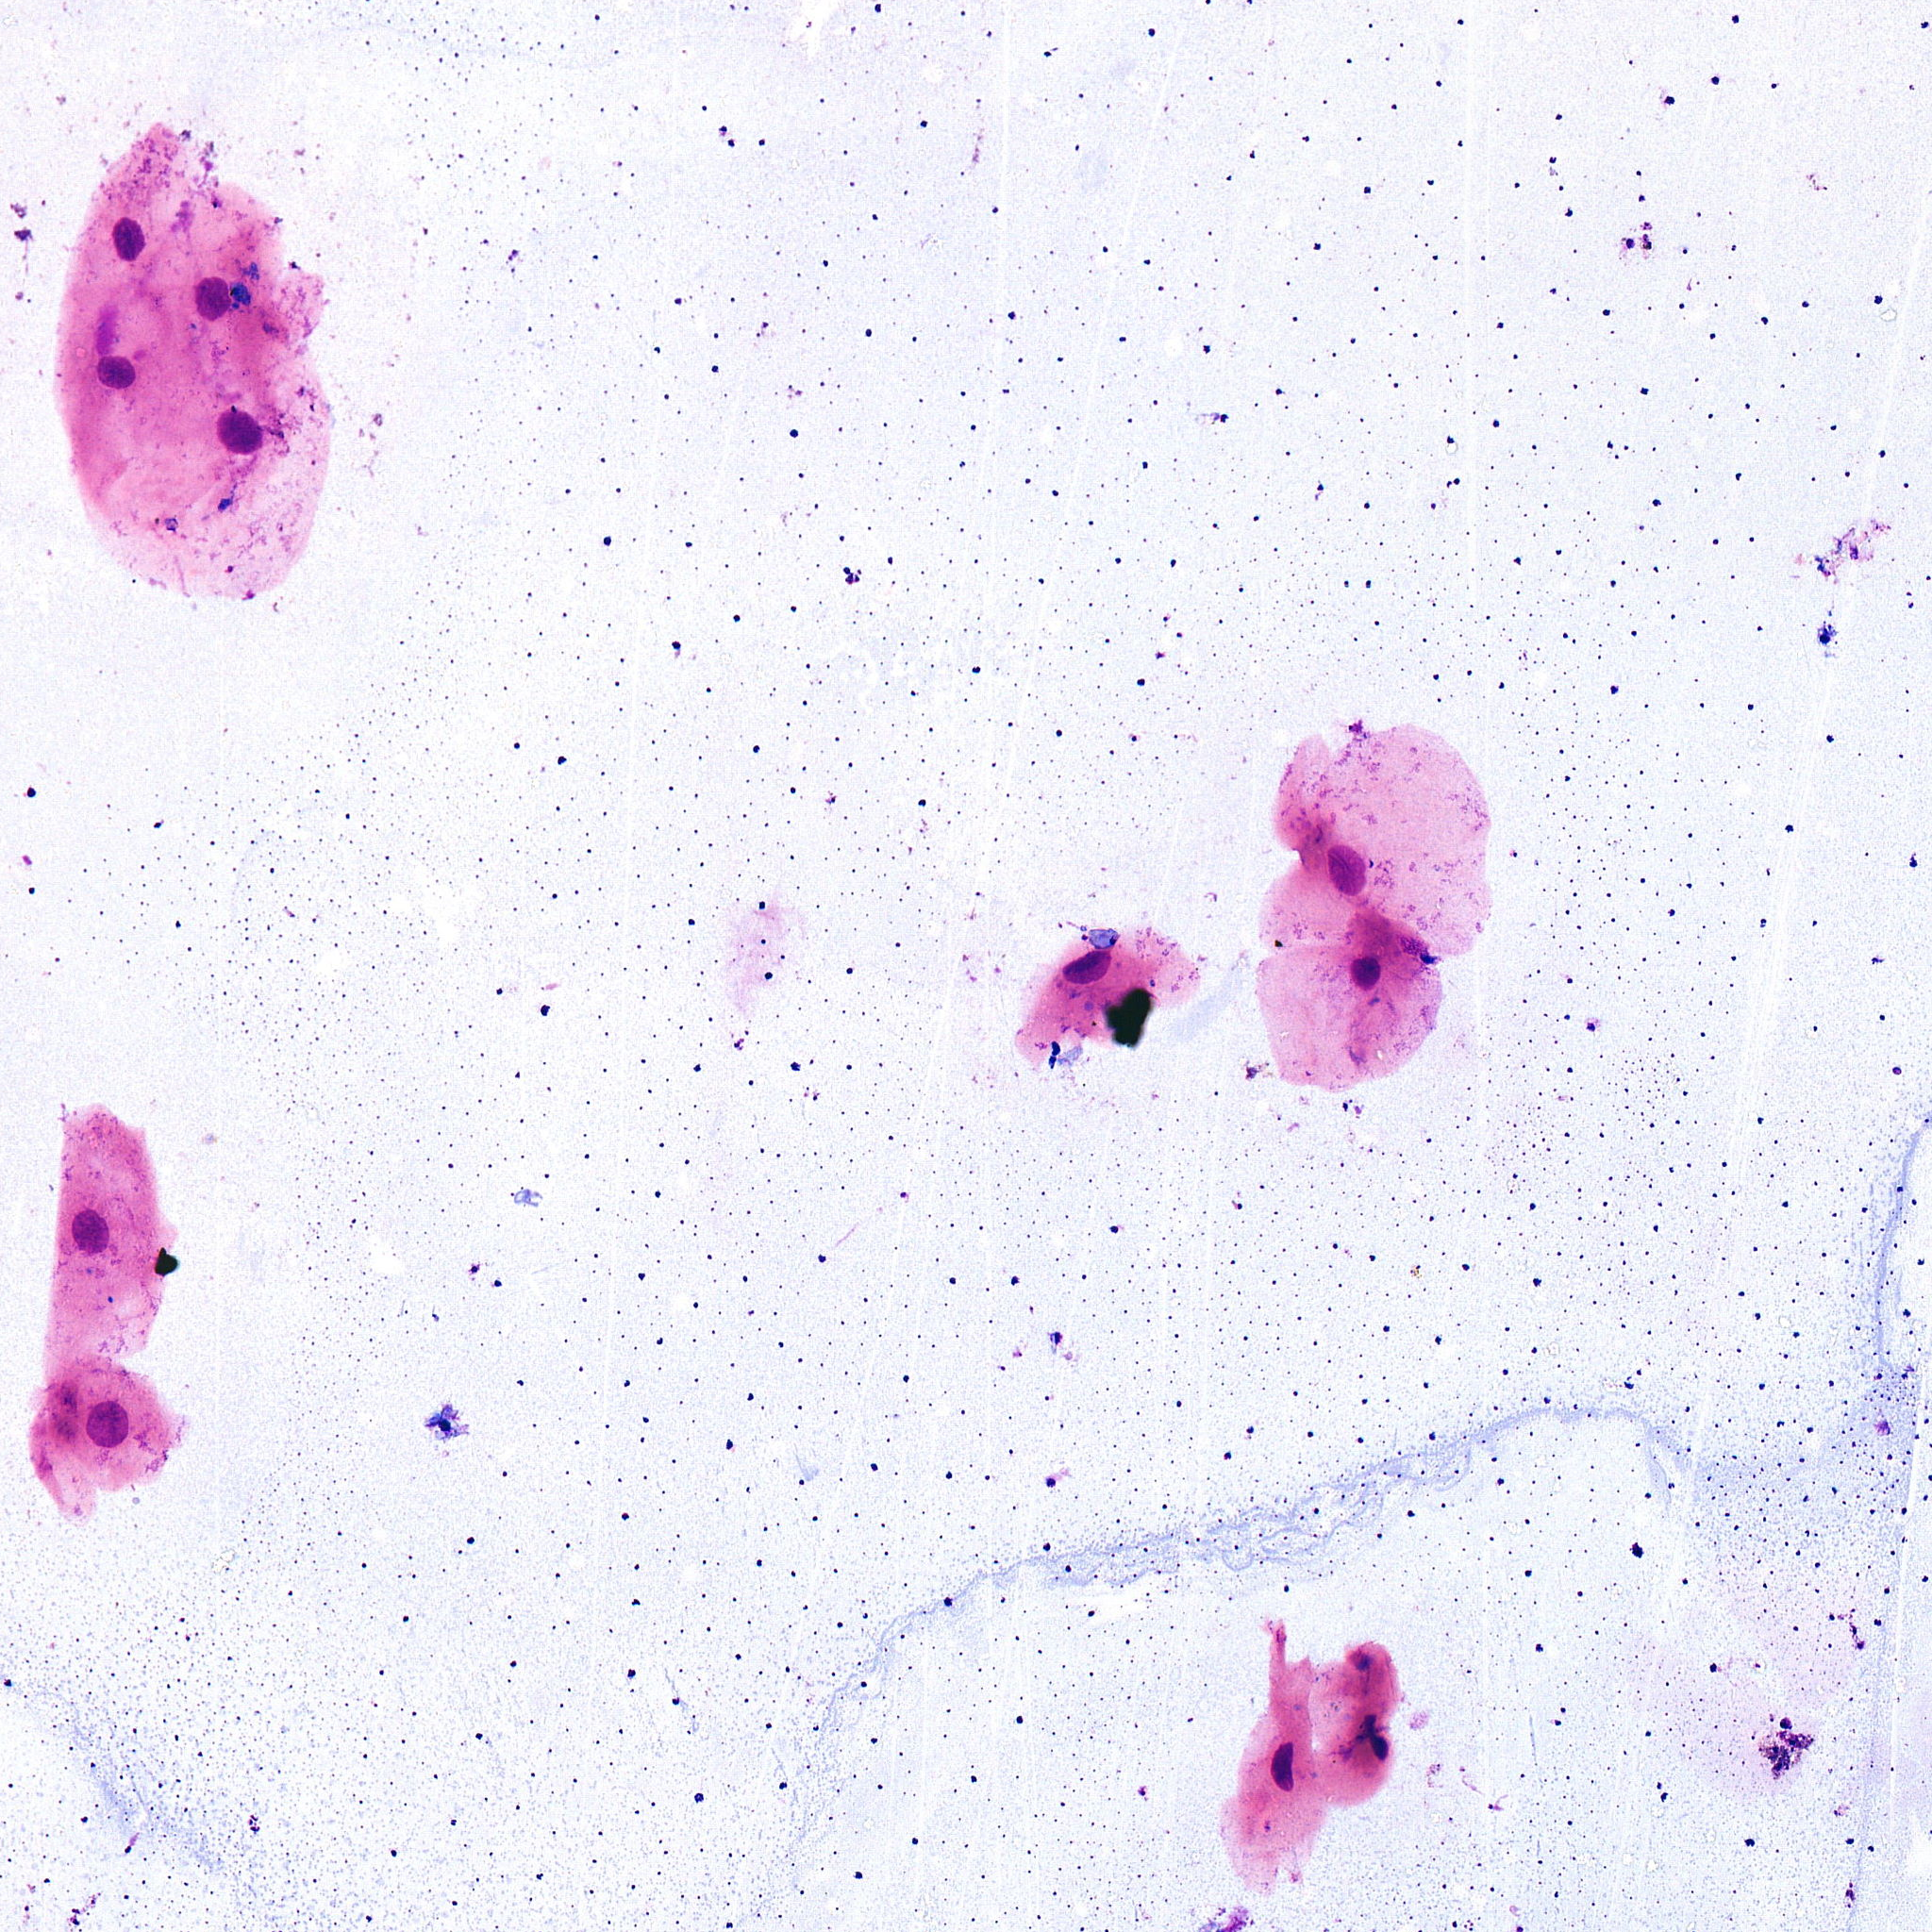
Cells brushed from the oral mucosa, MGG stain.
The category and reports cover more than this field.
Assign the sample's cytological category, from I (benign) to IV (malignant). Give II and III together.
Category I: normal or benign squamous epithelial cells, no cytological atypia.
First report, for the patient: Normal.
Second report, for this slide: Normal.
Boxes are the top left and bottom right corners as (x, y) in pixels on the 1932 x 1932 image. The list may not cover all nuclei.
Nuclei: (113, 218), (145, 262); (192, 277), (232, 321); (96, 354), (136, 390); (216, 408), (263, 455); (1327, 845), (1366, 896); (1063, 948), (1110, 986); (1349, 958), (1380, 990); (71, 1210), (108, 1256); (86, 1401), (130, 1449); (1271, 1743), (1293, 1790)